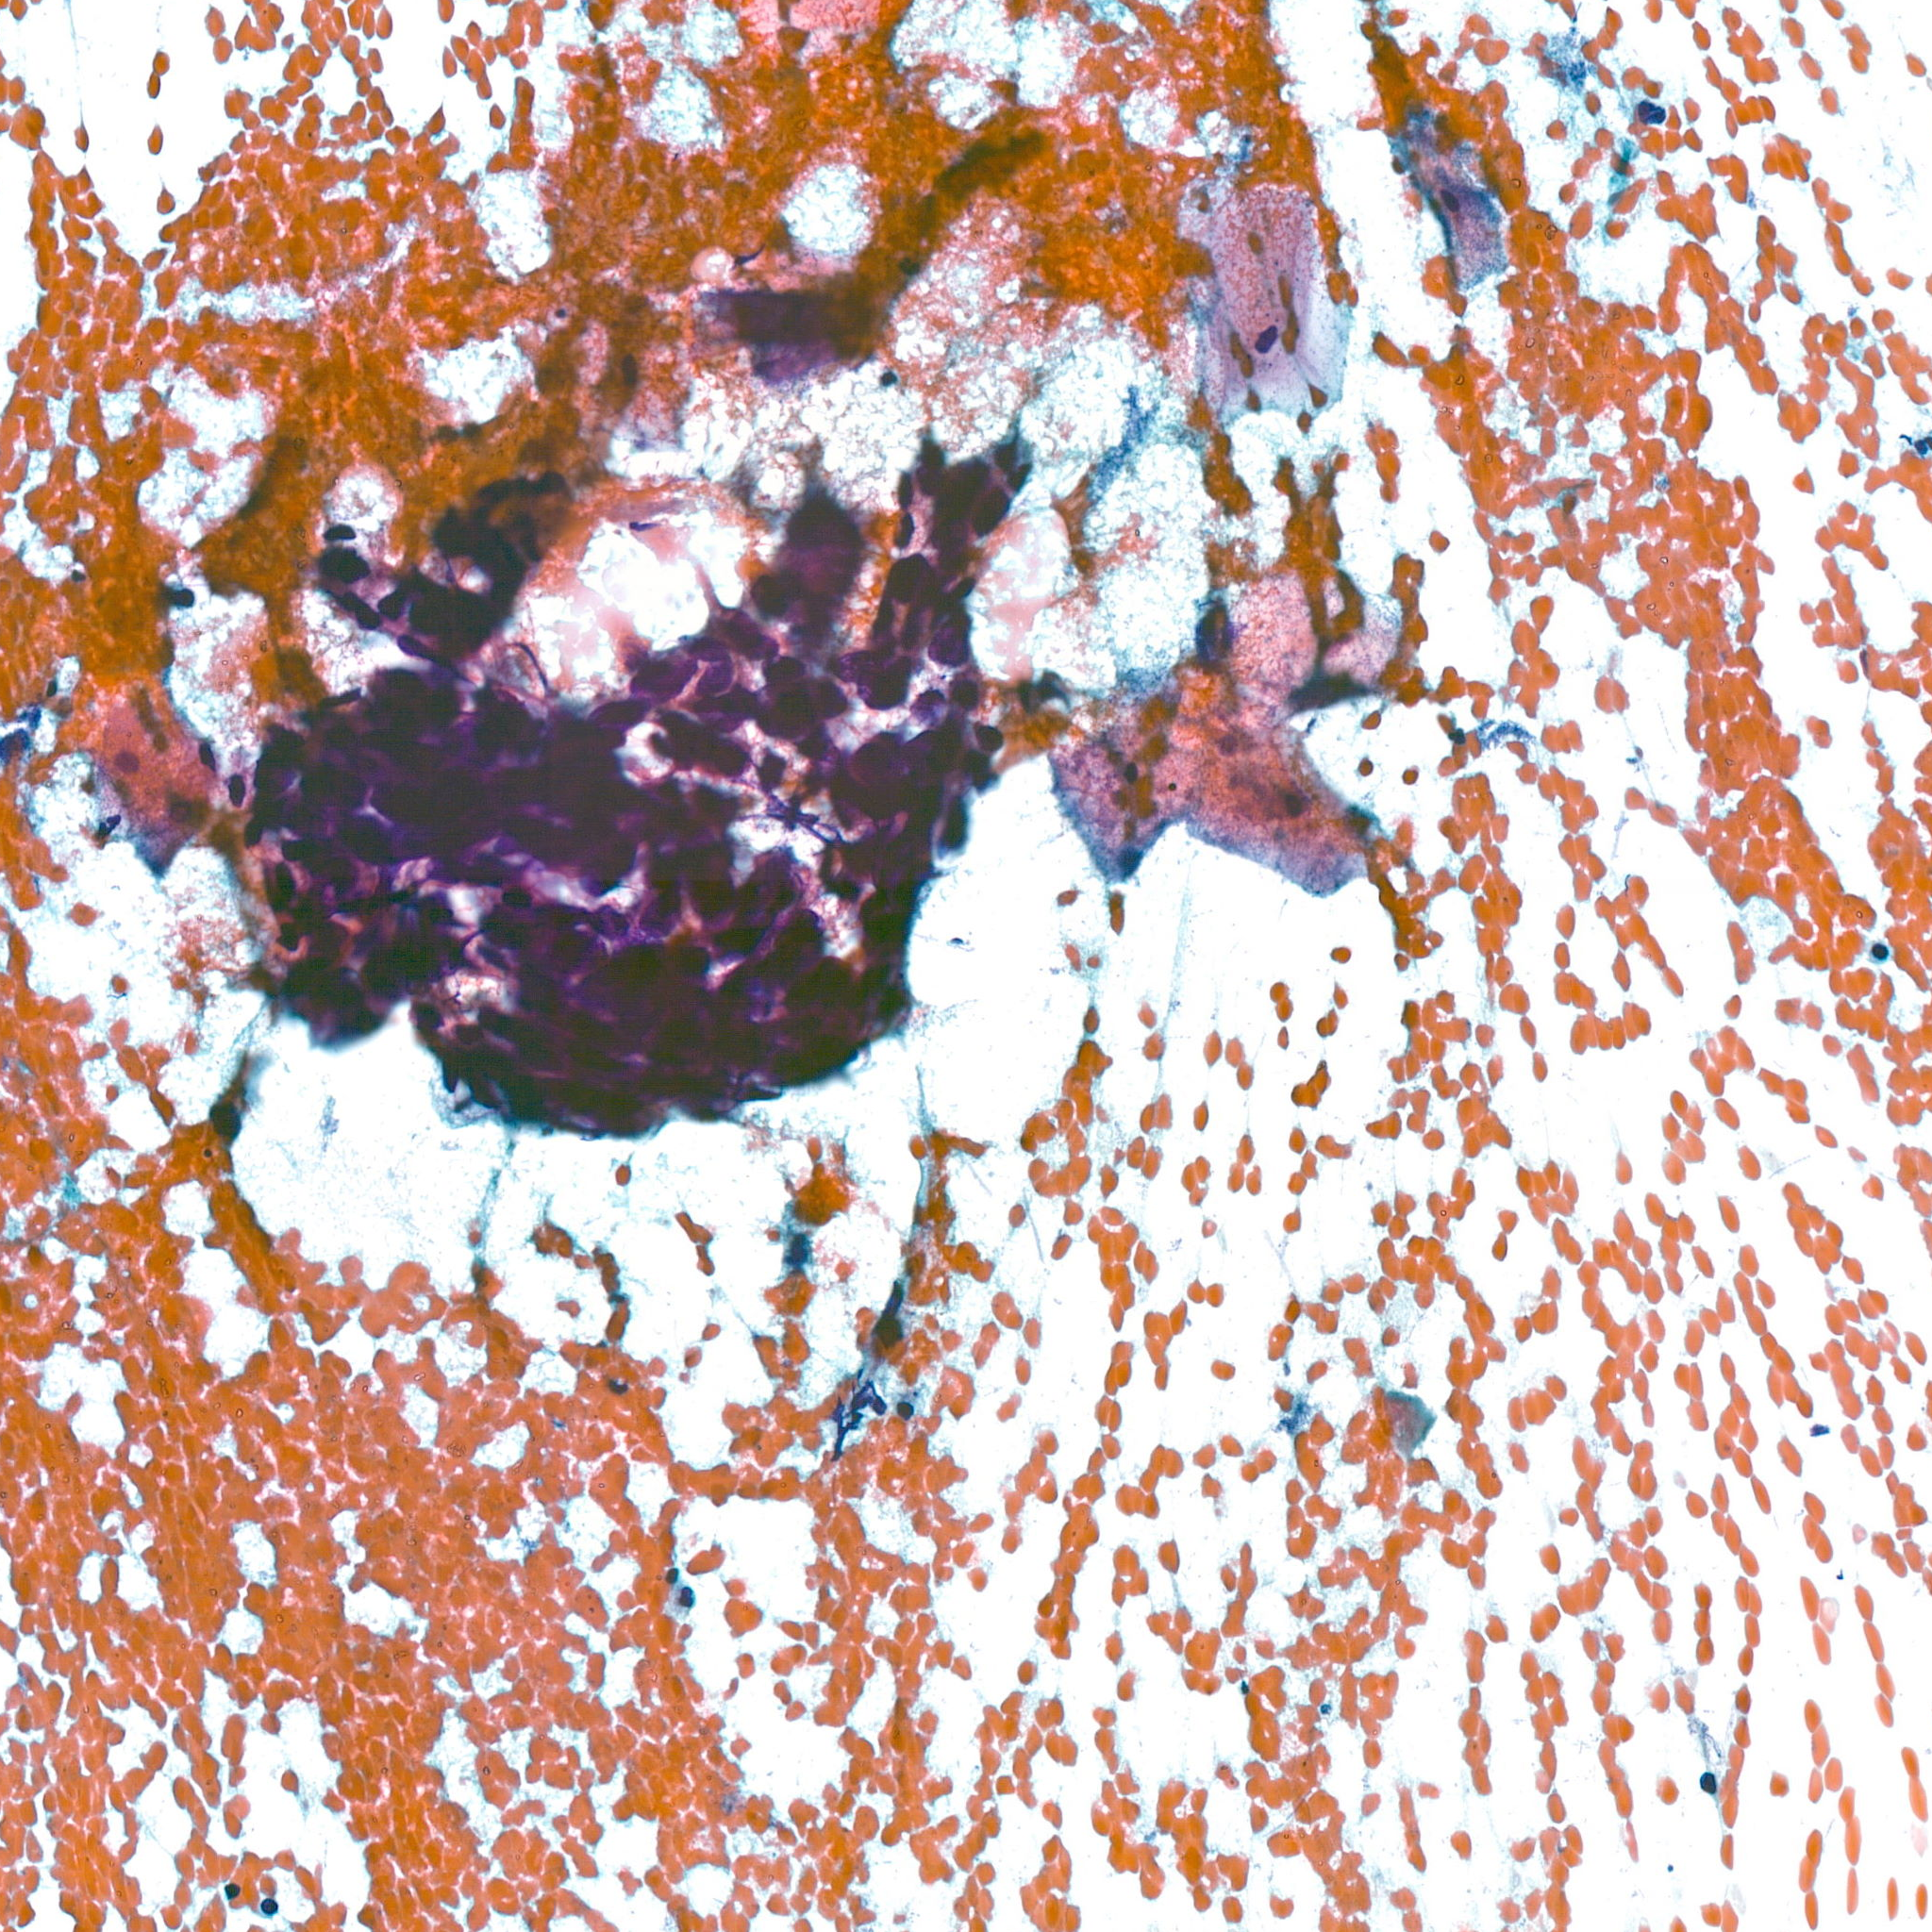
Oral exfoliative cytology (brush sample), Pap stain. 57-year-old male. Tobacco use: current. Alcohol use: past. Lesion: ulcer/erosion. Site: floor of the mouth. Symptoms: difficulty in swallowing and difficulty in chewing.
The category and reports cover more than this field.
Sample category II or III (scale I to IV): changes from mild to suspicious, short of a definite malignant diagnosis.
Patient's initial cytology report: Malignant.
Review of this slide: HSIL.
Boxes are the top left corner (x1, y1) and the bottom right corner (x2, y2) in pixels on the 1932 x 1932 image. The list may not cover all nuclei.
Nuclei: x1=1849, y1=318, x2=1866, y2=338; x1=974, y1=488, x2=1009, y2=538; x1=888, y1=553, x2=934, y2=603; x1=927, y1=630, x2=969, y2=668; x1=696, y1=662, x2=735, y2=697; x1=633, y1=658, x2=699, y2=704; x1=869, y1=657, x2=910, y2=712; x1=955, y1=679, x2=979, y2=712; x1=590, y1=700, x2=648, y2=728; x1=758, y1=690, x2=815, y2=739; x1=477, y1=689, x2=537, y2=763; x1=977, y1=724, x2=1004, y2=751; x1=854, y1=734, x2=906, y2=785; x1=253, y1=756, x2=296, y2=794; x1=303, y1=766, x2=366, y2=808; x1=226, y1=774, x2=246, y2=807; x1=341, y1=815, x2=394, y2=864; x1=501, y1=810, x2=582, y2=875; x1=271, y1=864, x2=298, y2=911; x1=691, y1=871, x2=734, y2=921; x1=641, y1=890, x2=679, y2=934; x1=591, y1=906, x2=628, y2=940; x1=1717, y1=1446, x2=1729, y2=1457